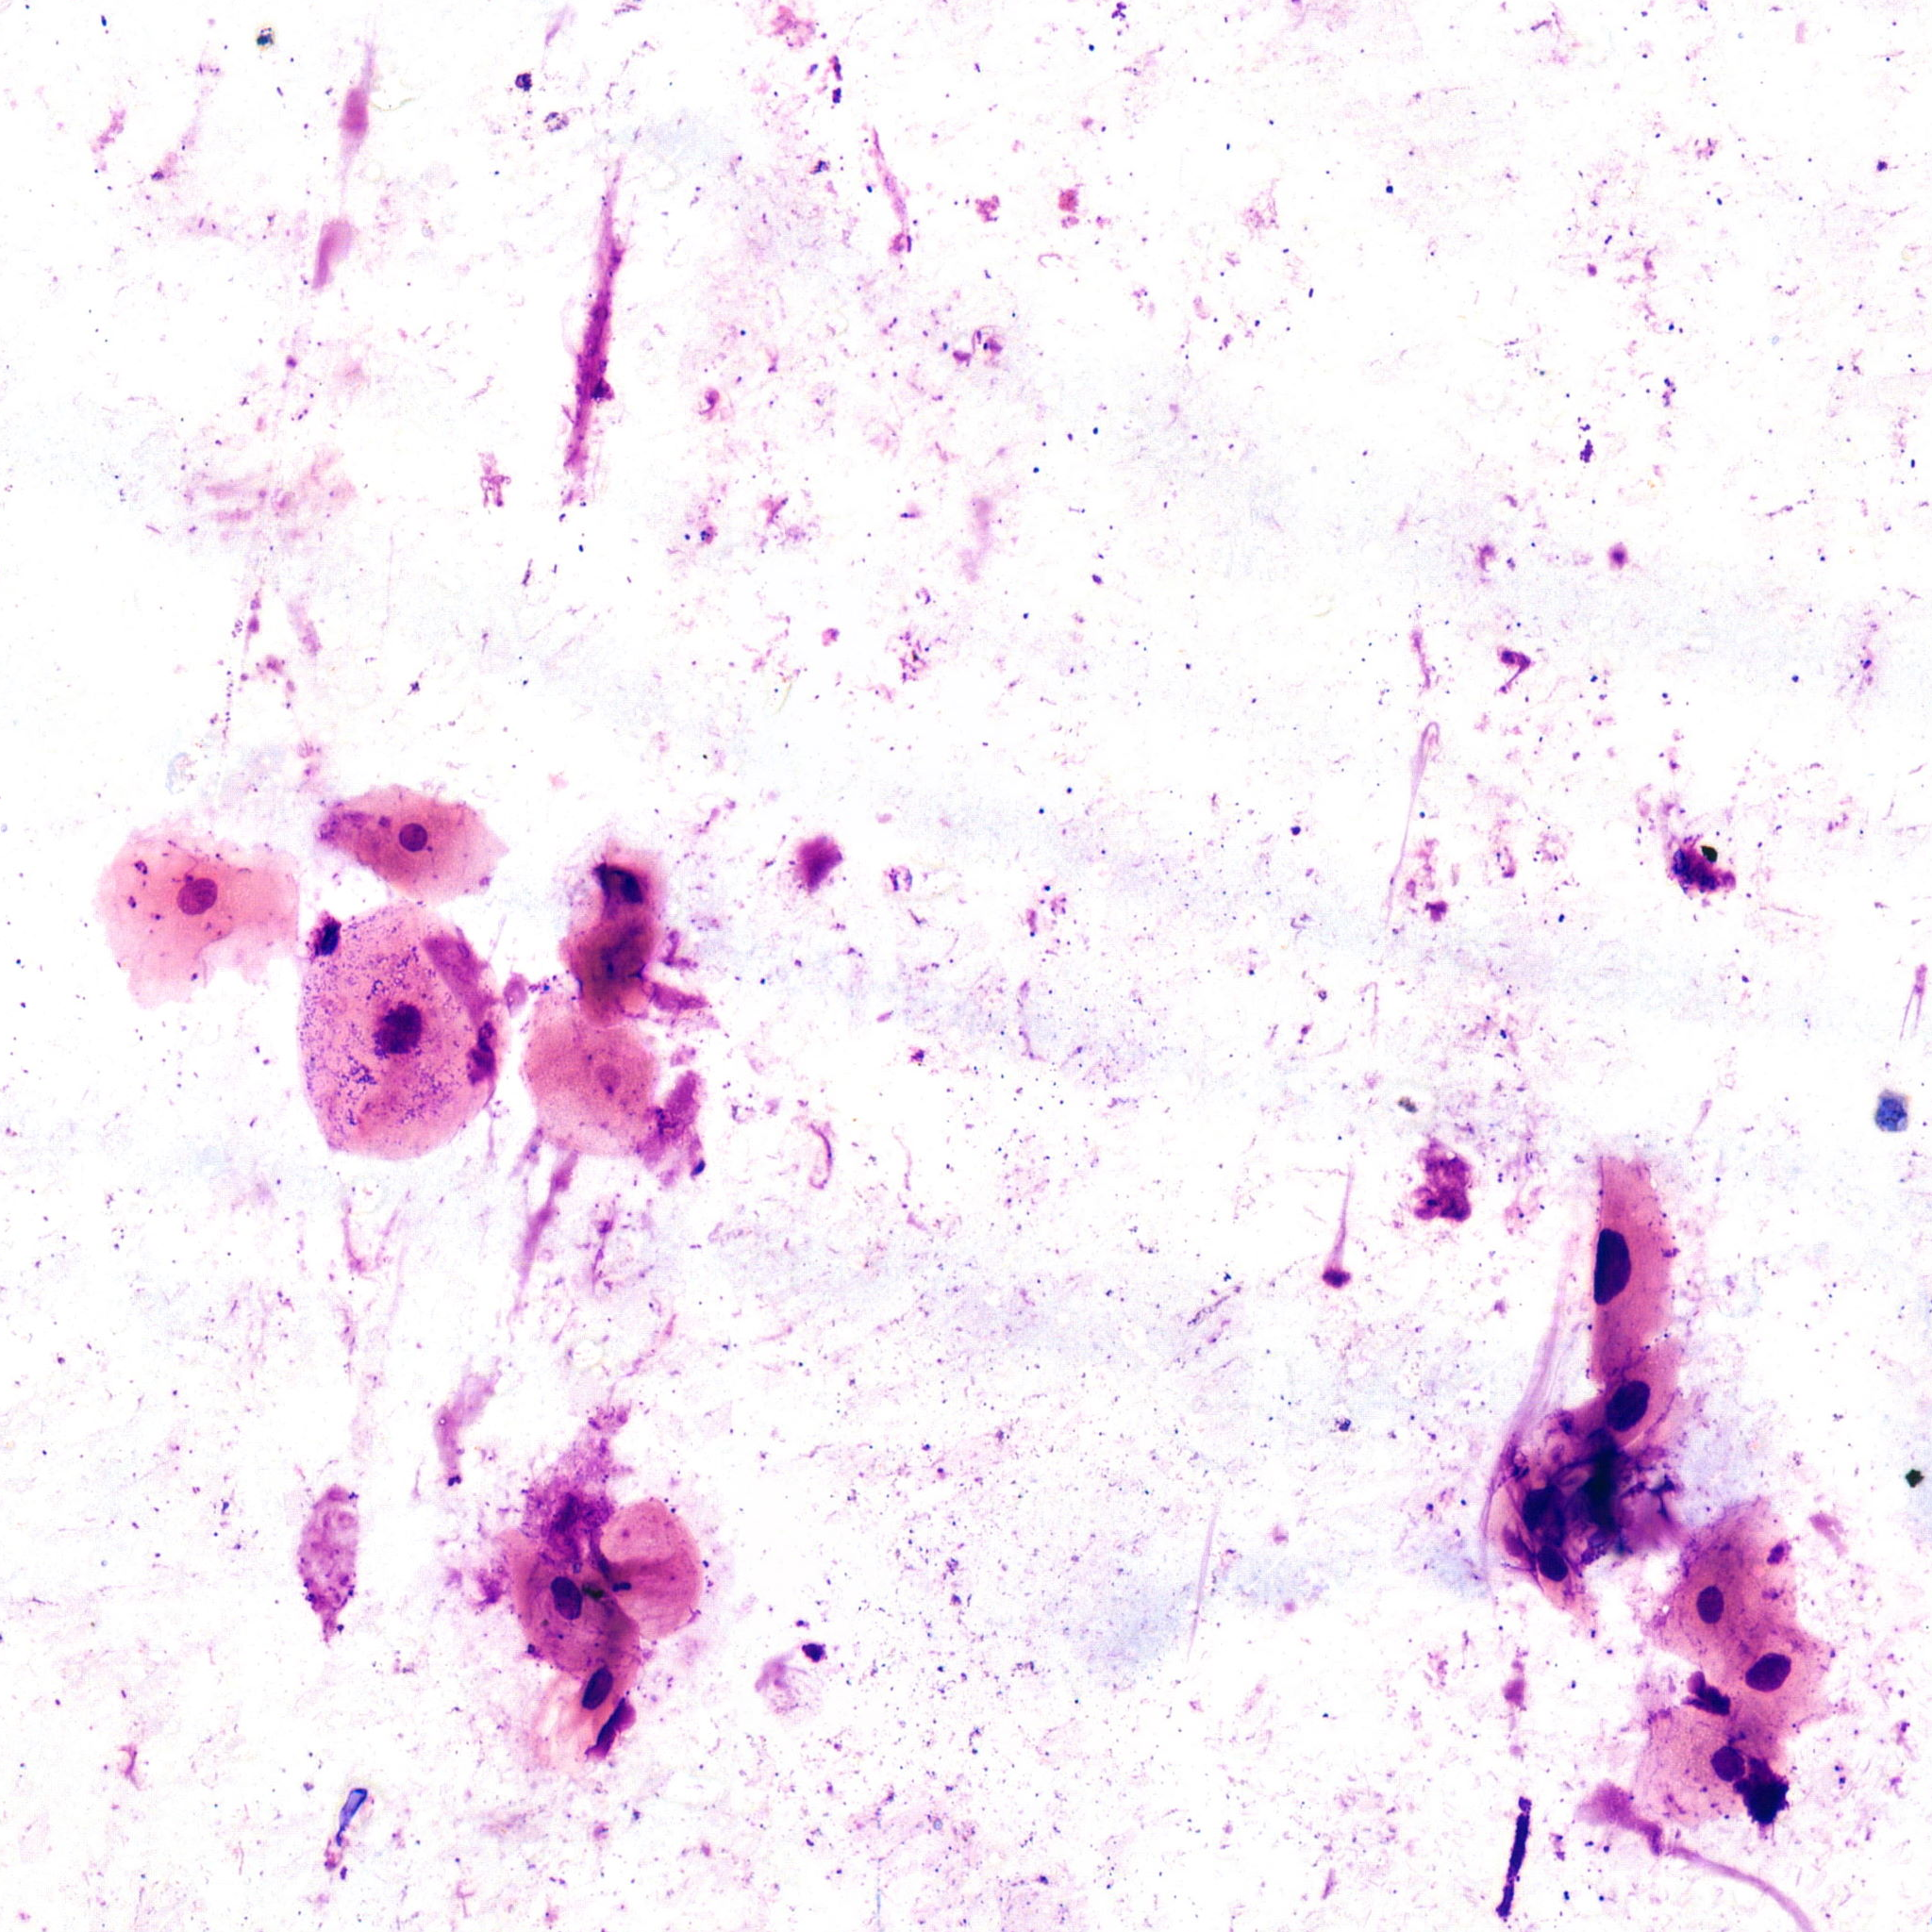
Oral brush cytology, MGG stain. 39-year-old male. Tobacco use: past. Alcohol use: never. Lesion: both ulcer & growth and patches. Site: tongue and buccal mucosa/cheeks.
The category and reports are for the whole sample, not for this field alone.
The sample was graded category IV on a scale from I to IV: malignant cells.
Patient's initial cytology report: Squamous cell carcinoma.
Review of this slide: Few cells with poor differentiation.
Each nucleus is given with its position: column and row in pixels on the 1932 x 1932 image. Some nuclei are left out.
Nuclei: column 412, row 837; column 197, row 894; column 398, row 1029; column 1611, row 1268; column 1628, row 1407; column 1553, row 1564; column 566, row 1597; column 1709, row 1604; column 1767, row 1672; column 598, row 1690; column 1729, row 1764